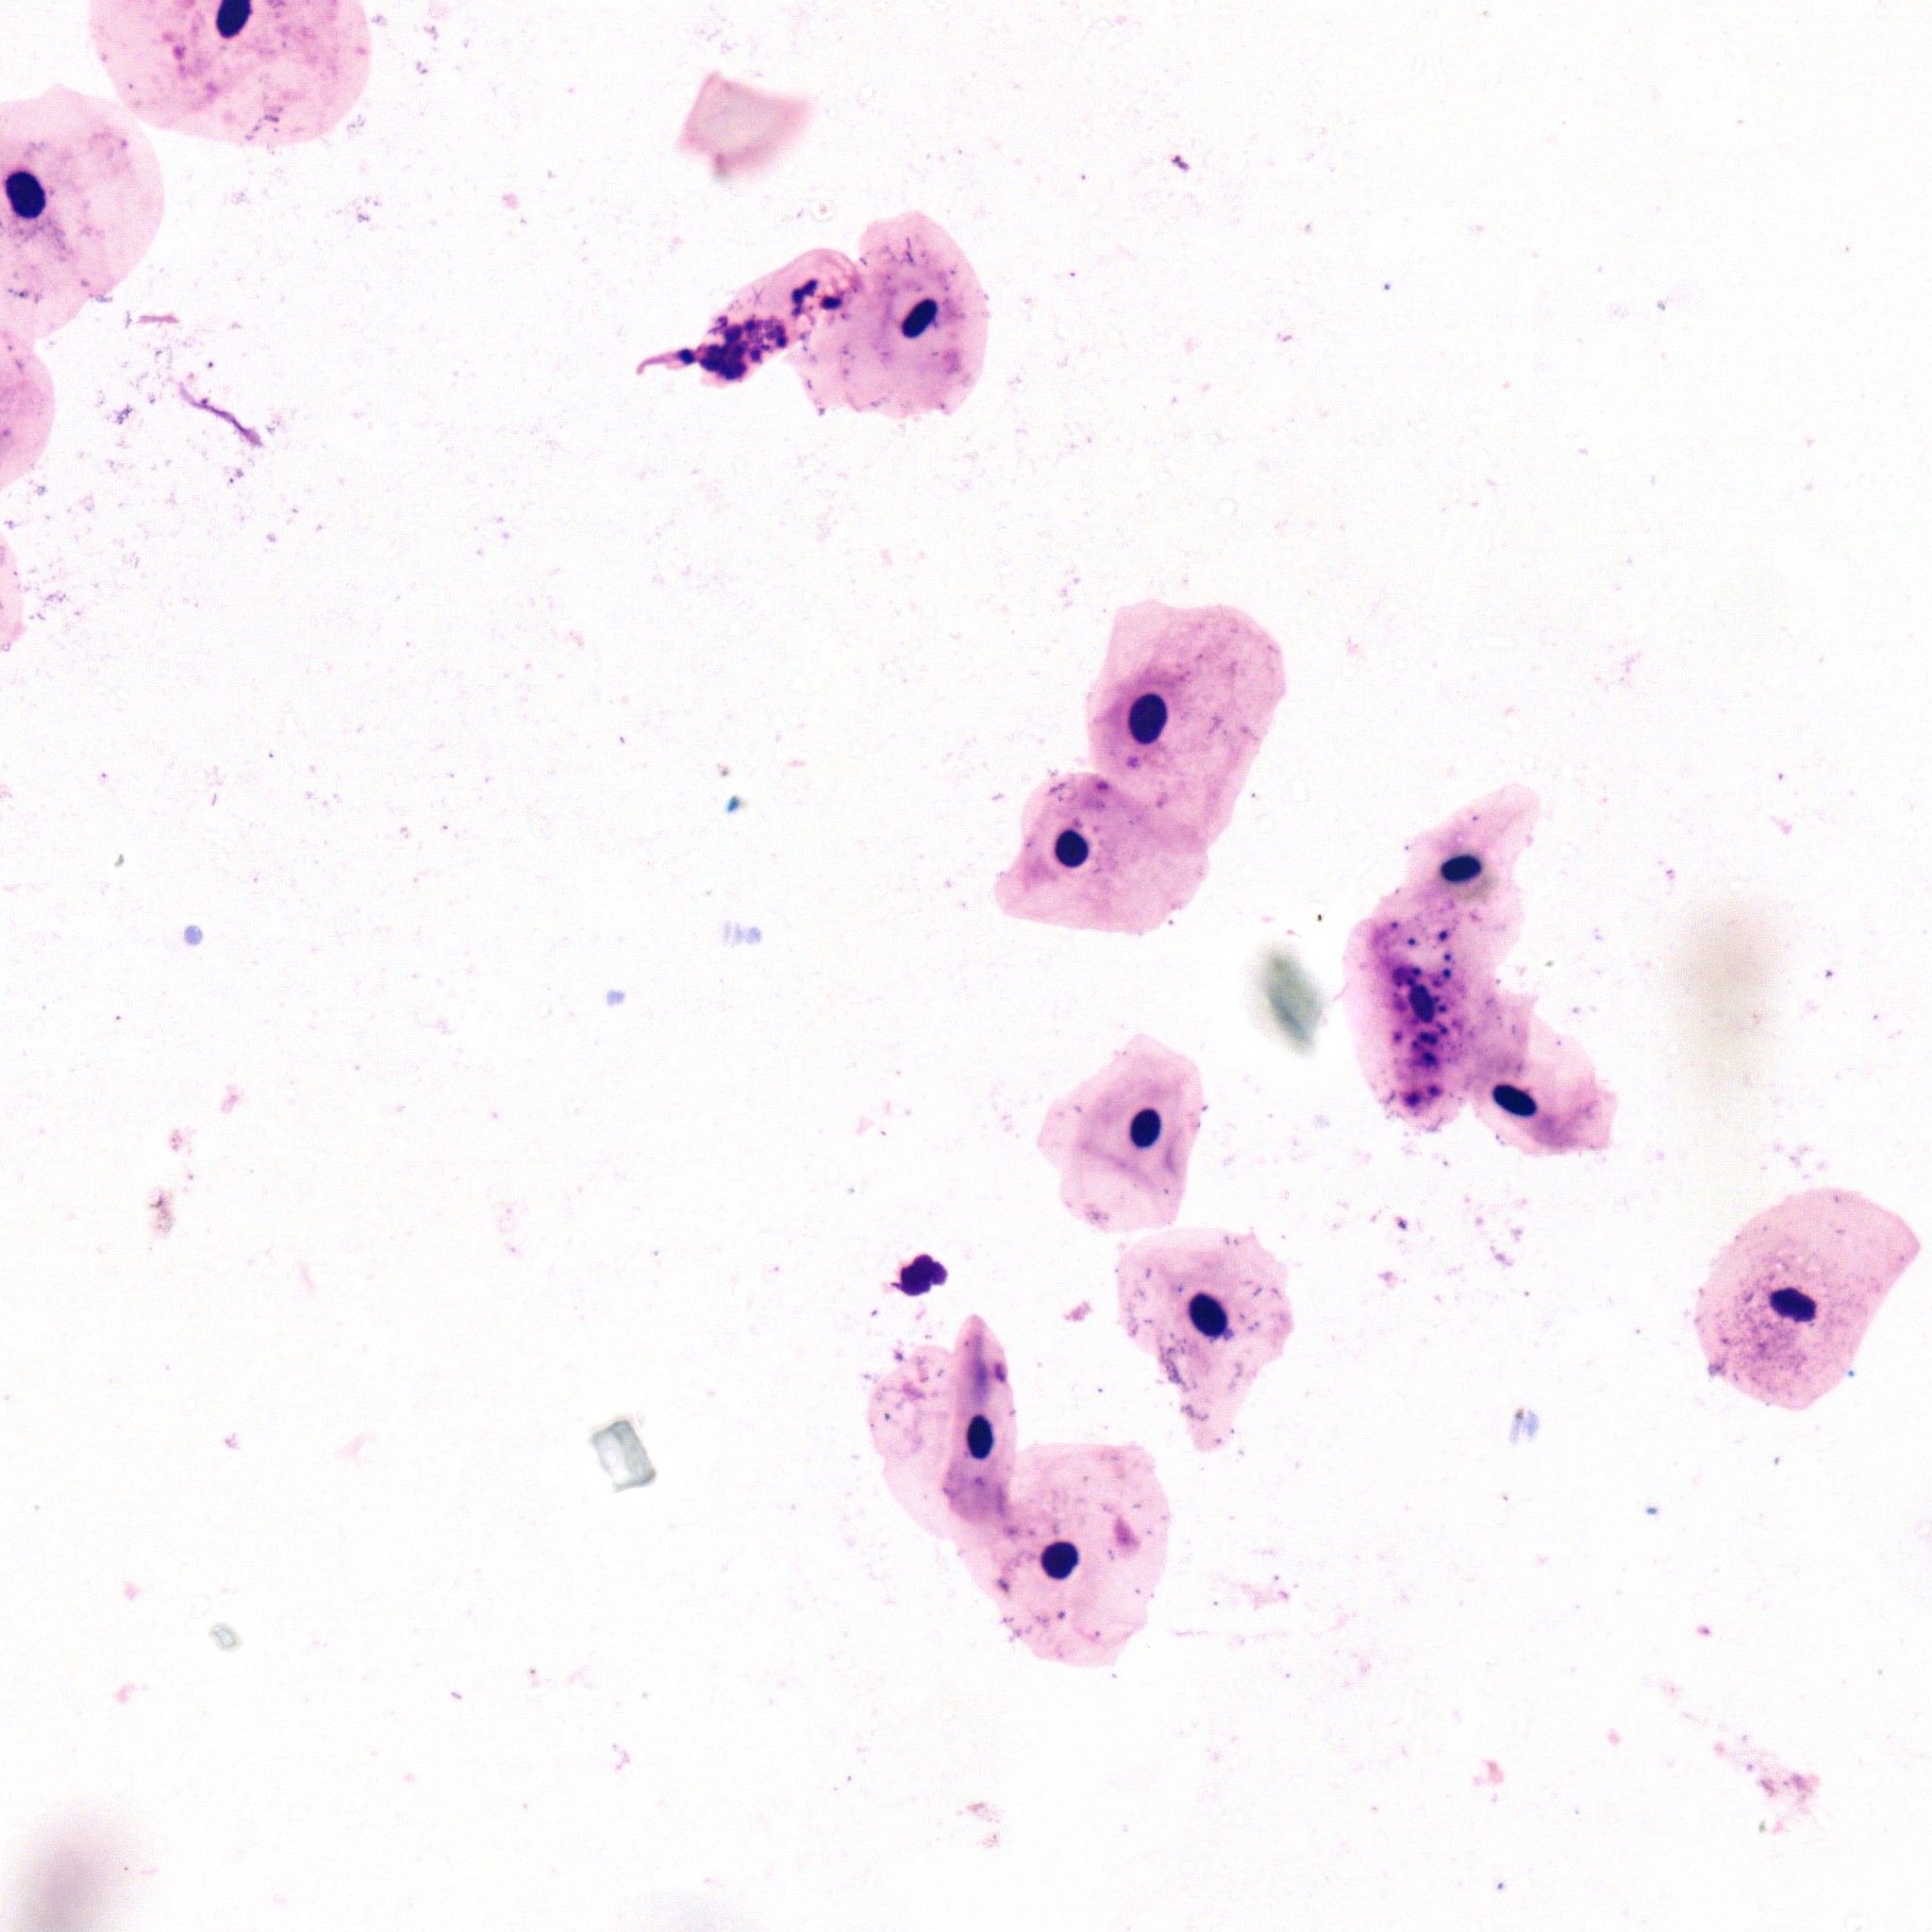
Brush smear from the mouth, May-Grünwald-Giemsa stain.
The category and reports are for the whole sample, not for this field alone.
Cytological category of the sample: I of IV, normal or benign squamous epithelial cells, no cytological atypia.
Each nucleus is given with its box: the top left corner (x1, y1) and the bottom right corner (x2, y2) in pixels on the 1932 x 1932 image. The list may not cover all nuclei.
Nuclei: x1=216, y1=0, x2=252, y2=41; x1=2, y1=170, x2=44, y2=218; x1=901, y1=297, x2=938, y2=339; x1=1128, y1=693, x2=1169, y2=744; x1=1055, y1=830, x2=1088, y2=868; x1=1441, y1=856, x2=1482, y2=883; x1=1407, y1=986, x2=1435, y2=1024; x1=1492, y1=1085, x2=1536, y2=1118; x1=1131, y1=1108, x2=1161, y2=1150; x1=1768, y1=1288, x2=1818, y2=1321; x1=1189, y1=1293, x2=1228, y2=1341; x1=967, y1=1415, x2=992, y2=1461; x1=1040, y1=1542, x2=1078, y2=1580
Patient's initial cytology report: Normal.
Review of this slide: Normal.